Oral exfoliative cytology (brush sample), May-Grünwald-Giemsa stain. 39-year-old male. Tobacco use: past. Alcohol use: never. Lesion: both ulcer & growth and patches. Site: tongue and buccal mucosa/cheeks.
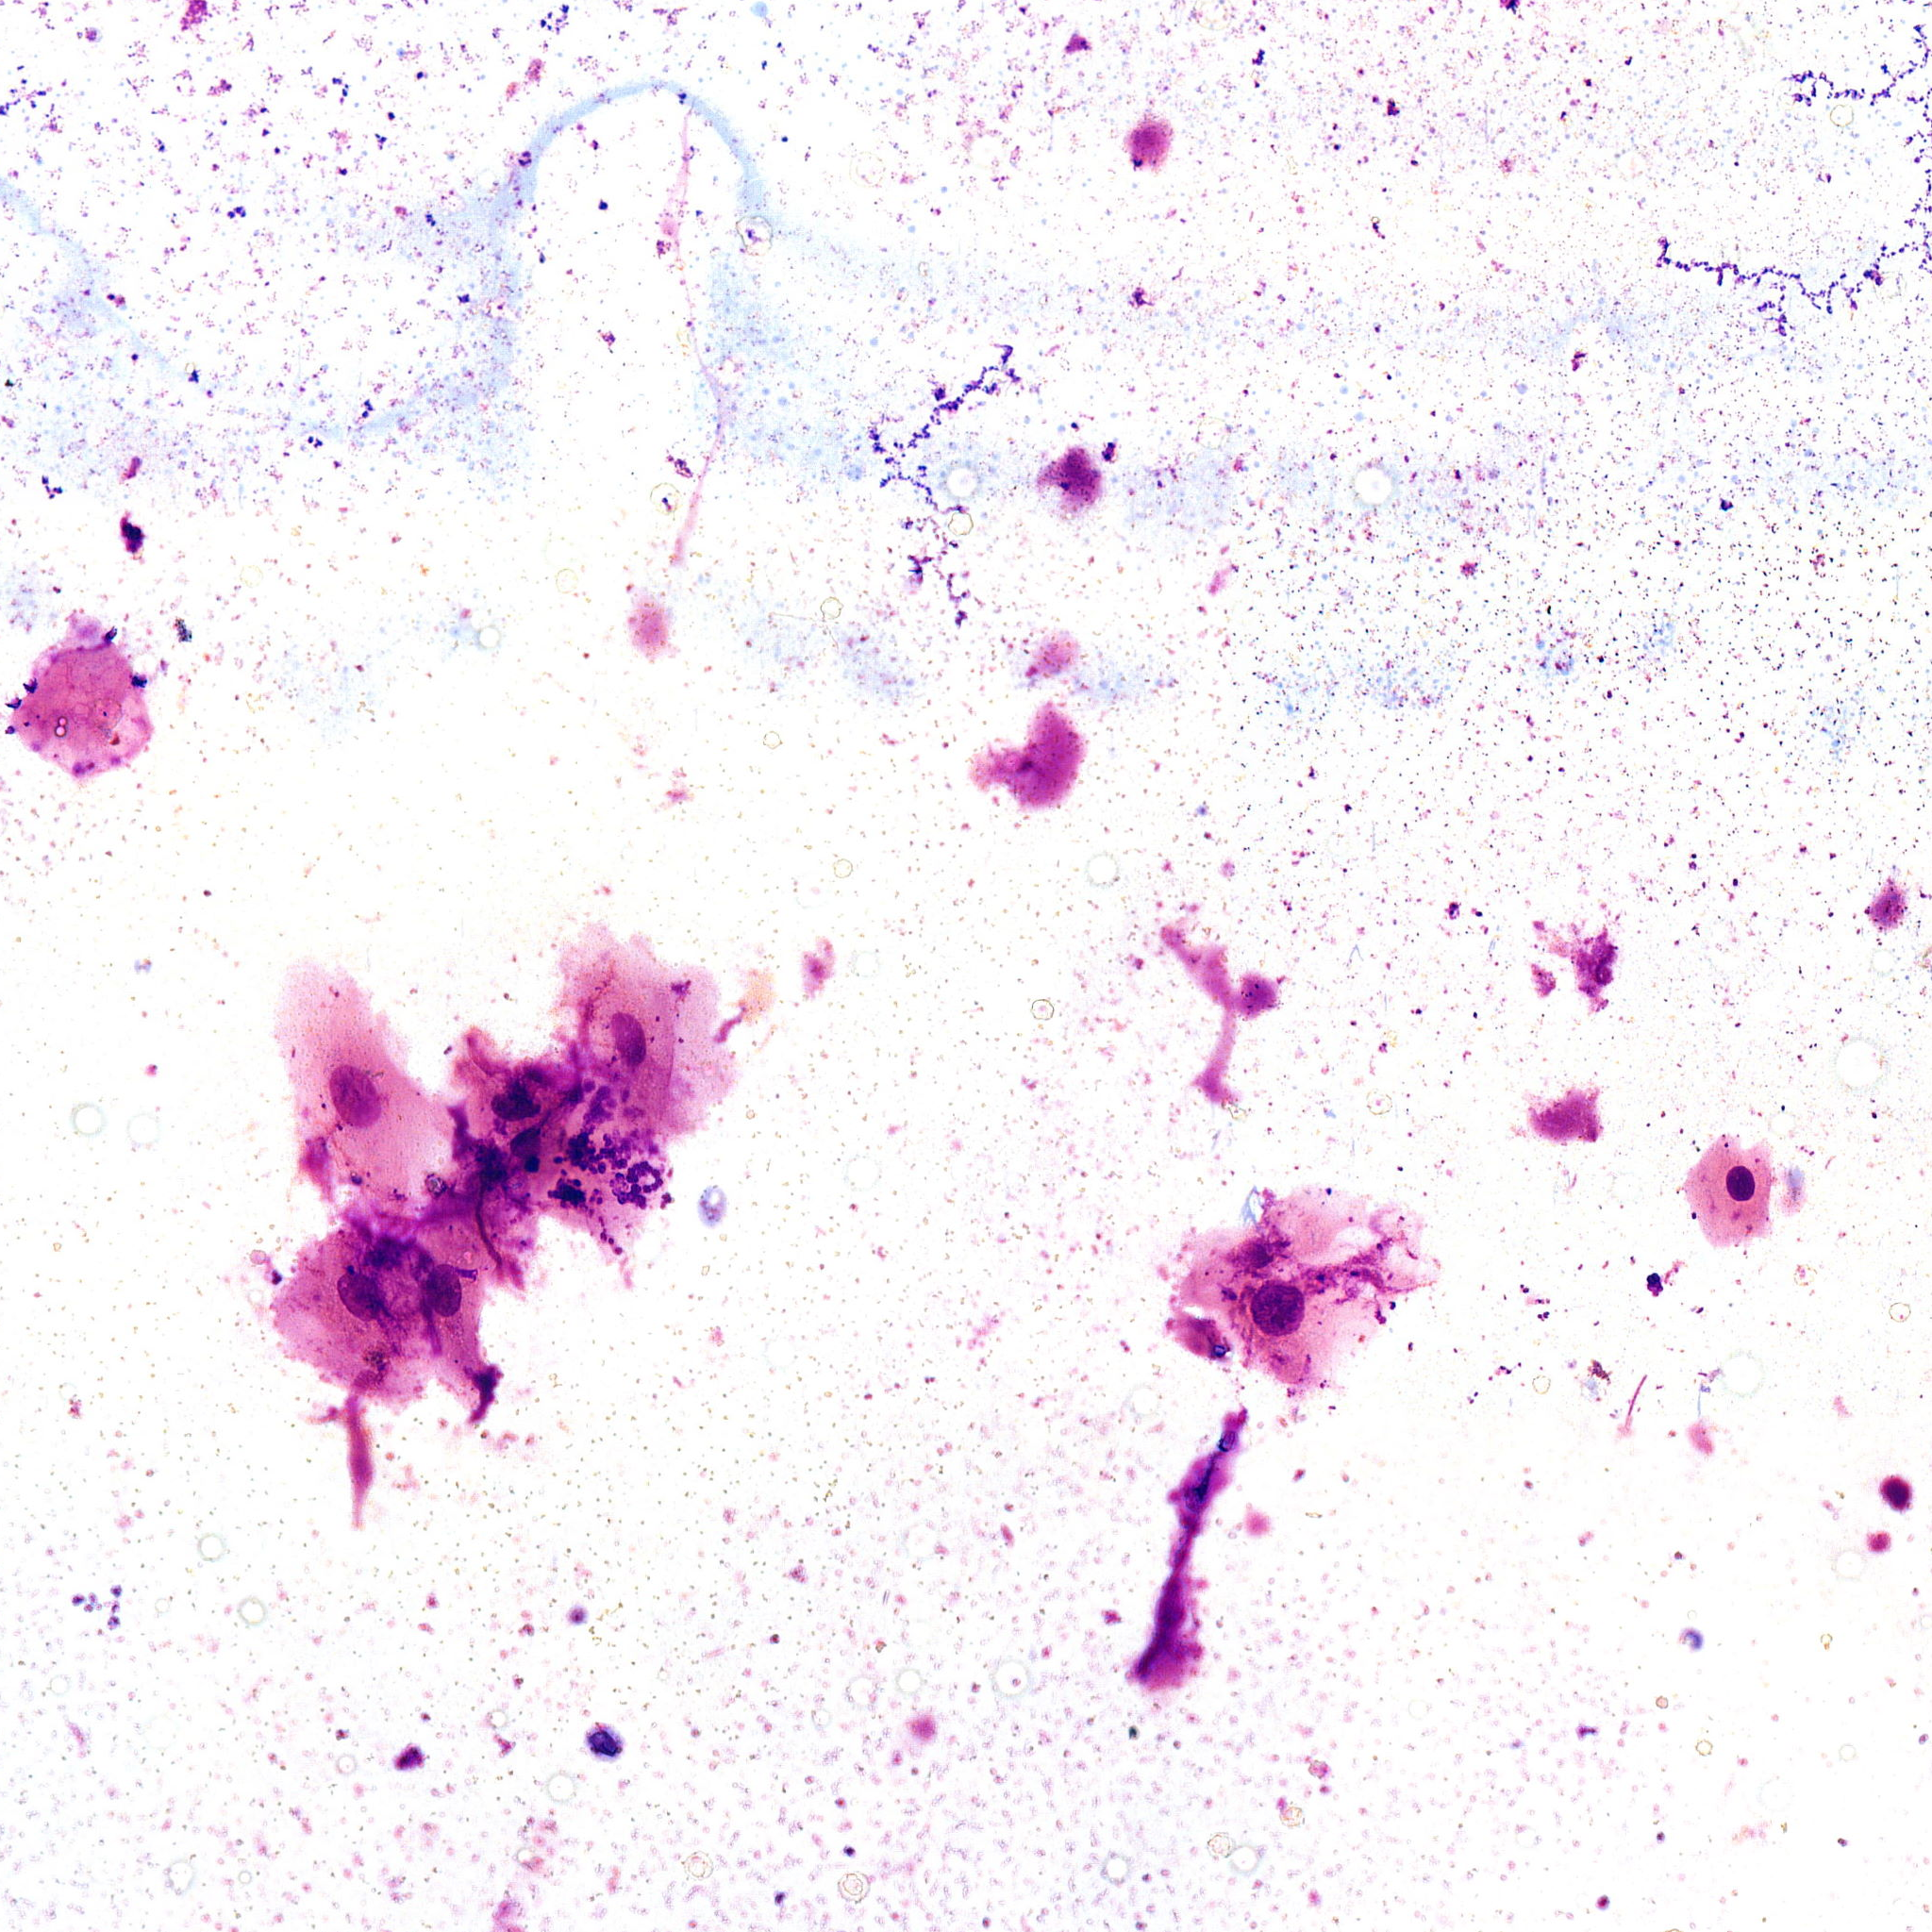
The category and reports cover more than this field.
Sample category IV (scale I to IV): malignant cells.
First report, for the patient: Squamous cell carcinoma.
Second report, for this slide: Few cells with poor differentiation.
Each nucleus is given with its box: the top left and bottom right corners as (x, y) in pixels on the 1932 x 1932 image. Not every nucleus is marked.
Nuclei: (609, 1011), (645, 1067); (328, 1065), (378, 1126); (1726, 1165), (1755, 1201); (429, 1264), (461, 1316); (339, 1273), (383, 1319); (1251, 1283), (1305, 1334)